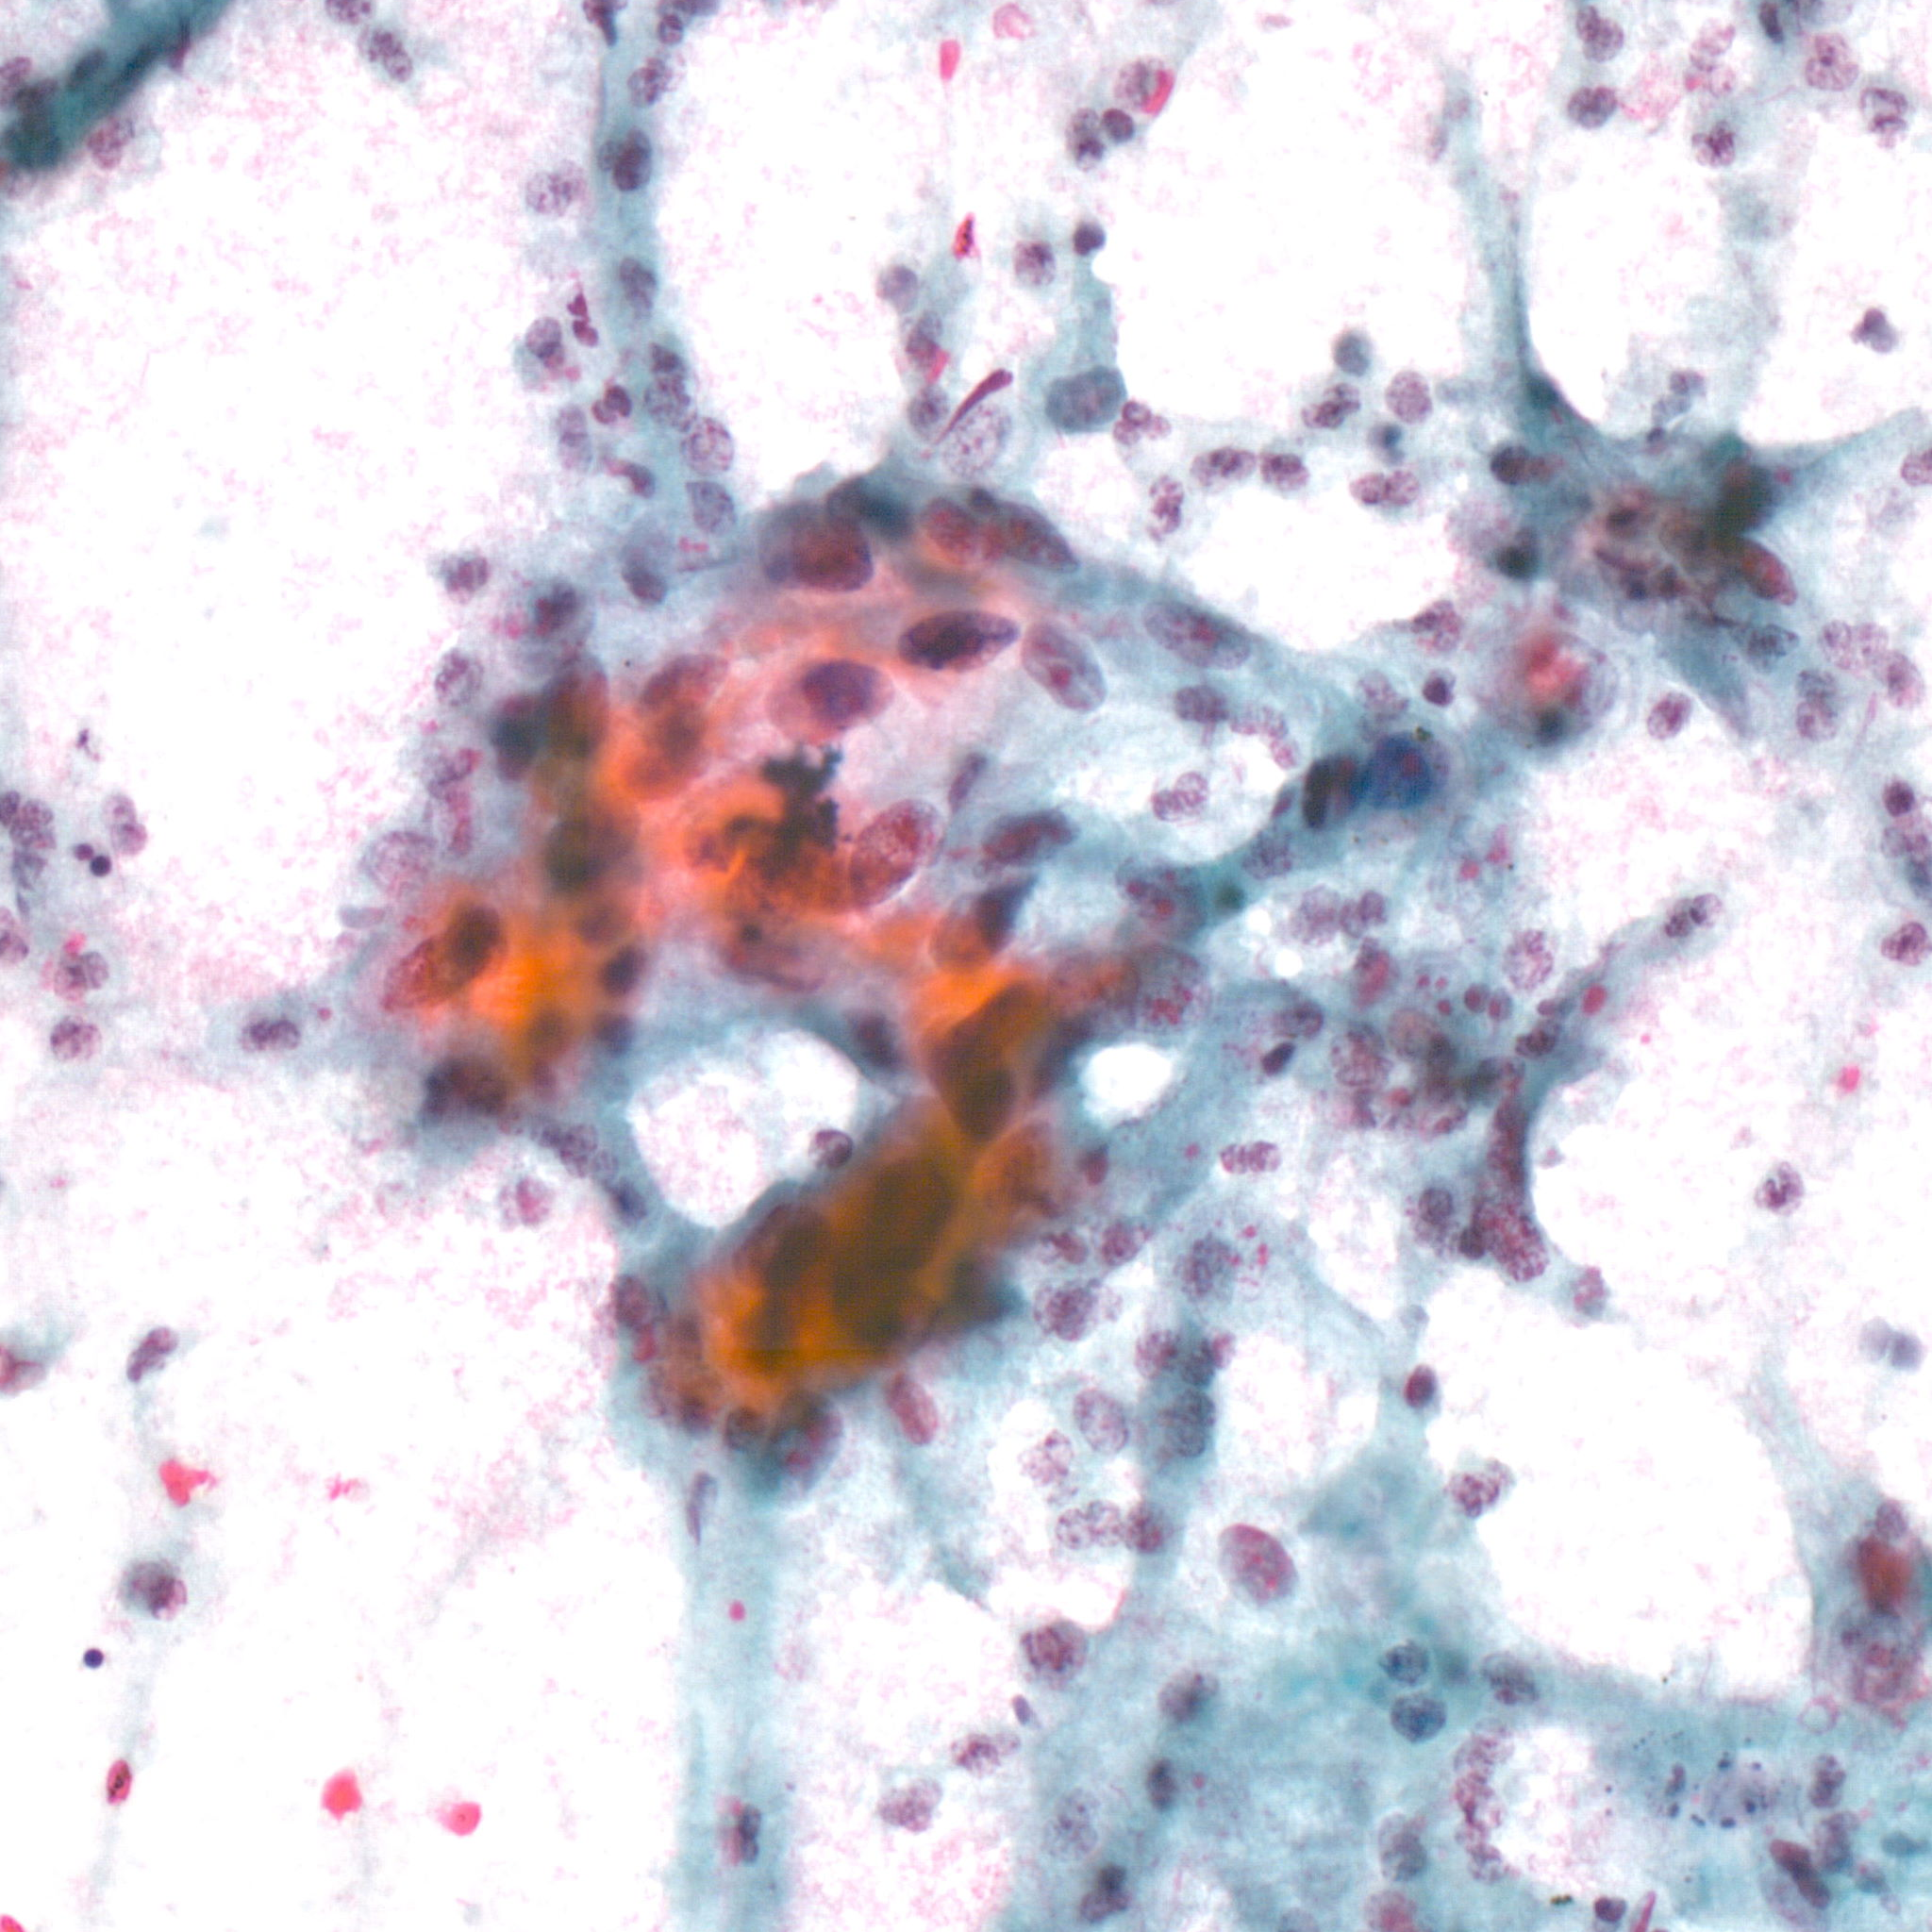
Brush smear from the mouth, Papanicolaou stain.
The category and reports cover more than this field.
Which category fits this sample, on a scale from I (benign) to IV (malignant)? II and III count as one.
Category IV: malignant cells with marked atypia.
First report, for the patient: Squamous cell carcinoma.
Second report, for this slide: Cell scant, binucleation, crumpled chromatin visible; SCC.
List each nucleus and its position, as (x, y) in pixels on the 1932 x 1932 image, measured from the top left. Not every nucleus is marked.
Nuclei: (1087, 400); (977, 441); (954, 531); (1032, 537); (809, 546); (1196, 632); (956, 641); (1063, 665); (829, 701); (894, 852); (442, 960); (1164, 991)